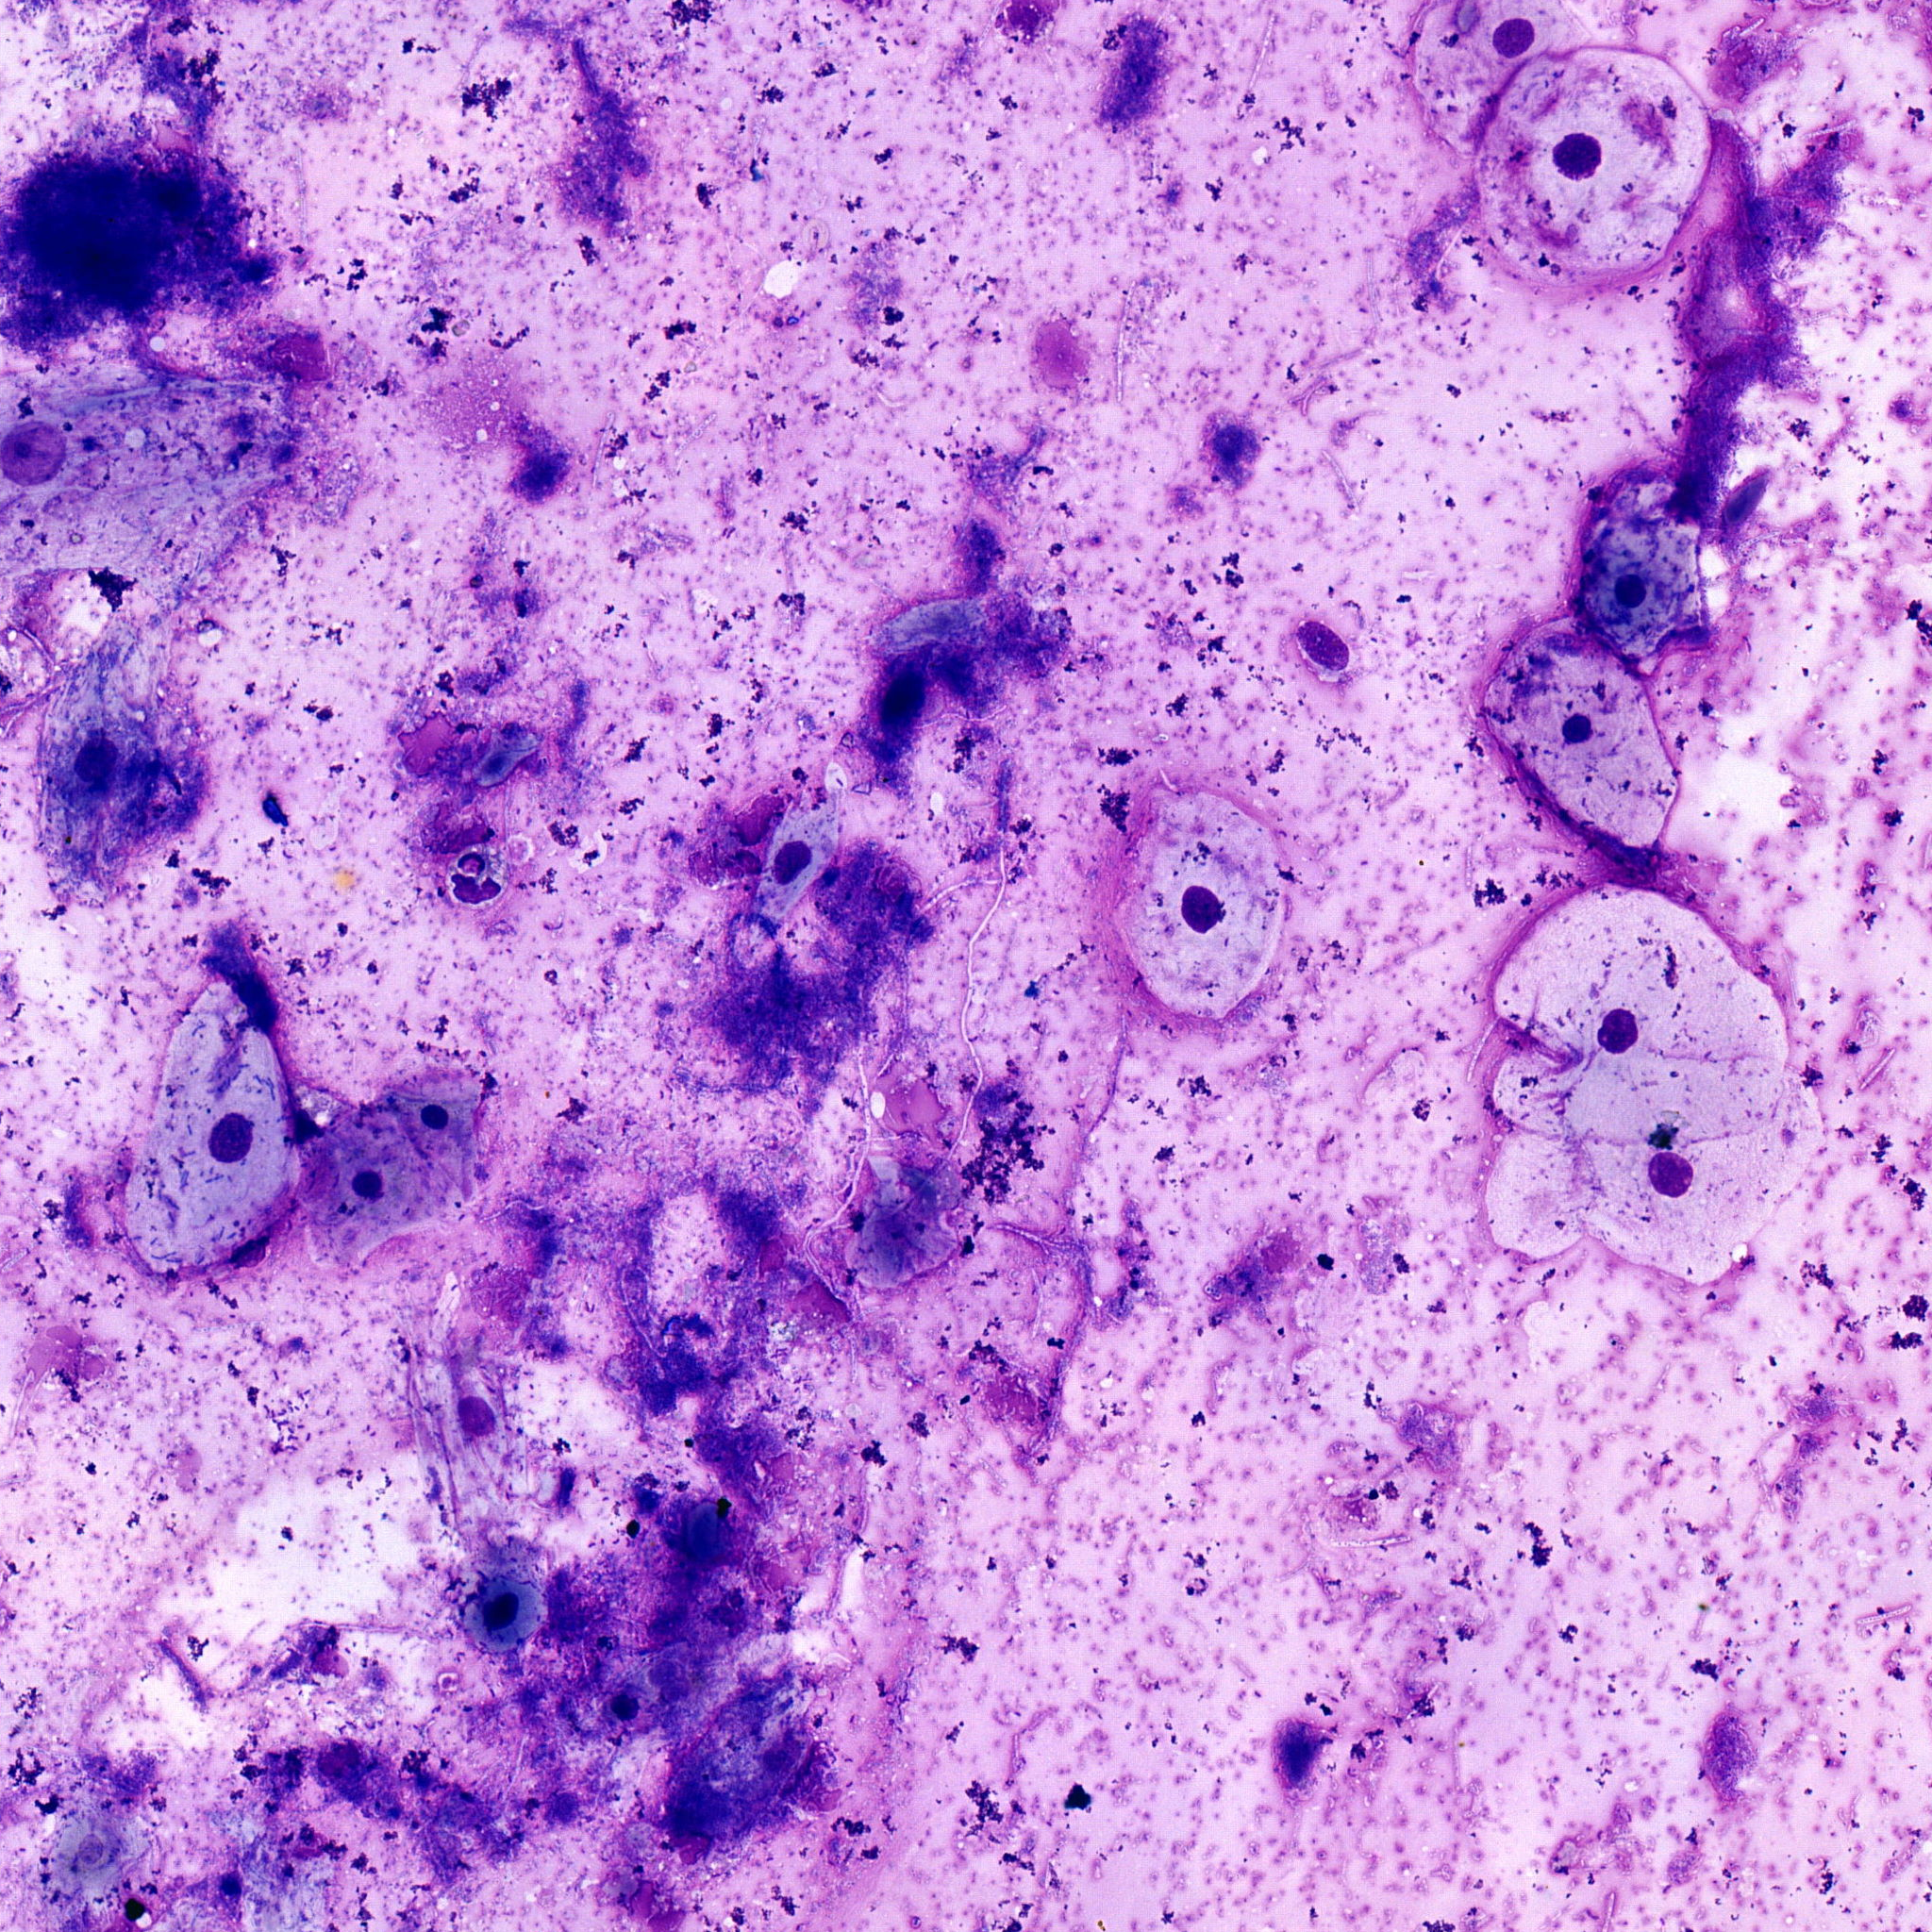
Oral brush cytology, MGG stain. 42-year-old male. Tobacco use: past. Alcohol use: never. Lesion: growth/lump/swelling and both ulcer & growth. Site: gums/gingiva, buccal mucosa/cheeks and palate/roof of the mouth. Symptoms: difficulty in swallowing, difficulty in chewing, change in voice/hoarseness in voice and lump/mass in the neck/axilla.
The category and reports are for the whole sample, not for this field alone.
Sample category II or III (scale I to IV): mild changes up to atypical or suspicious cells, not definitely malignant.
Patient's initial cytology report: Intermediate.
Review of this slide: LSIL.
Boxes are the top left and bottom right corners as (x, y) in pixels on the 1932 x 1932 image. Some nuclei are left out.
Nuclei: (1492, 18), (1533, 58); (1553, 133), (1600, 180); (75, 730), (117, 787); (771, 841), (810, 884); (1181, 886), (1224, 932); (1597, 1008), (1637, 1053); (208, 1114), (252, 1161); (1647, 1151), (1692, 1197); (352, 1173), (381, 1196); (219, 1871), (242, 1899); (125, 1898), (145, 1921)